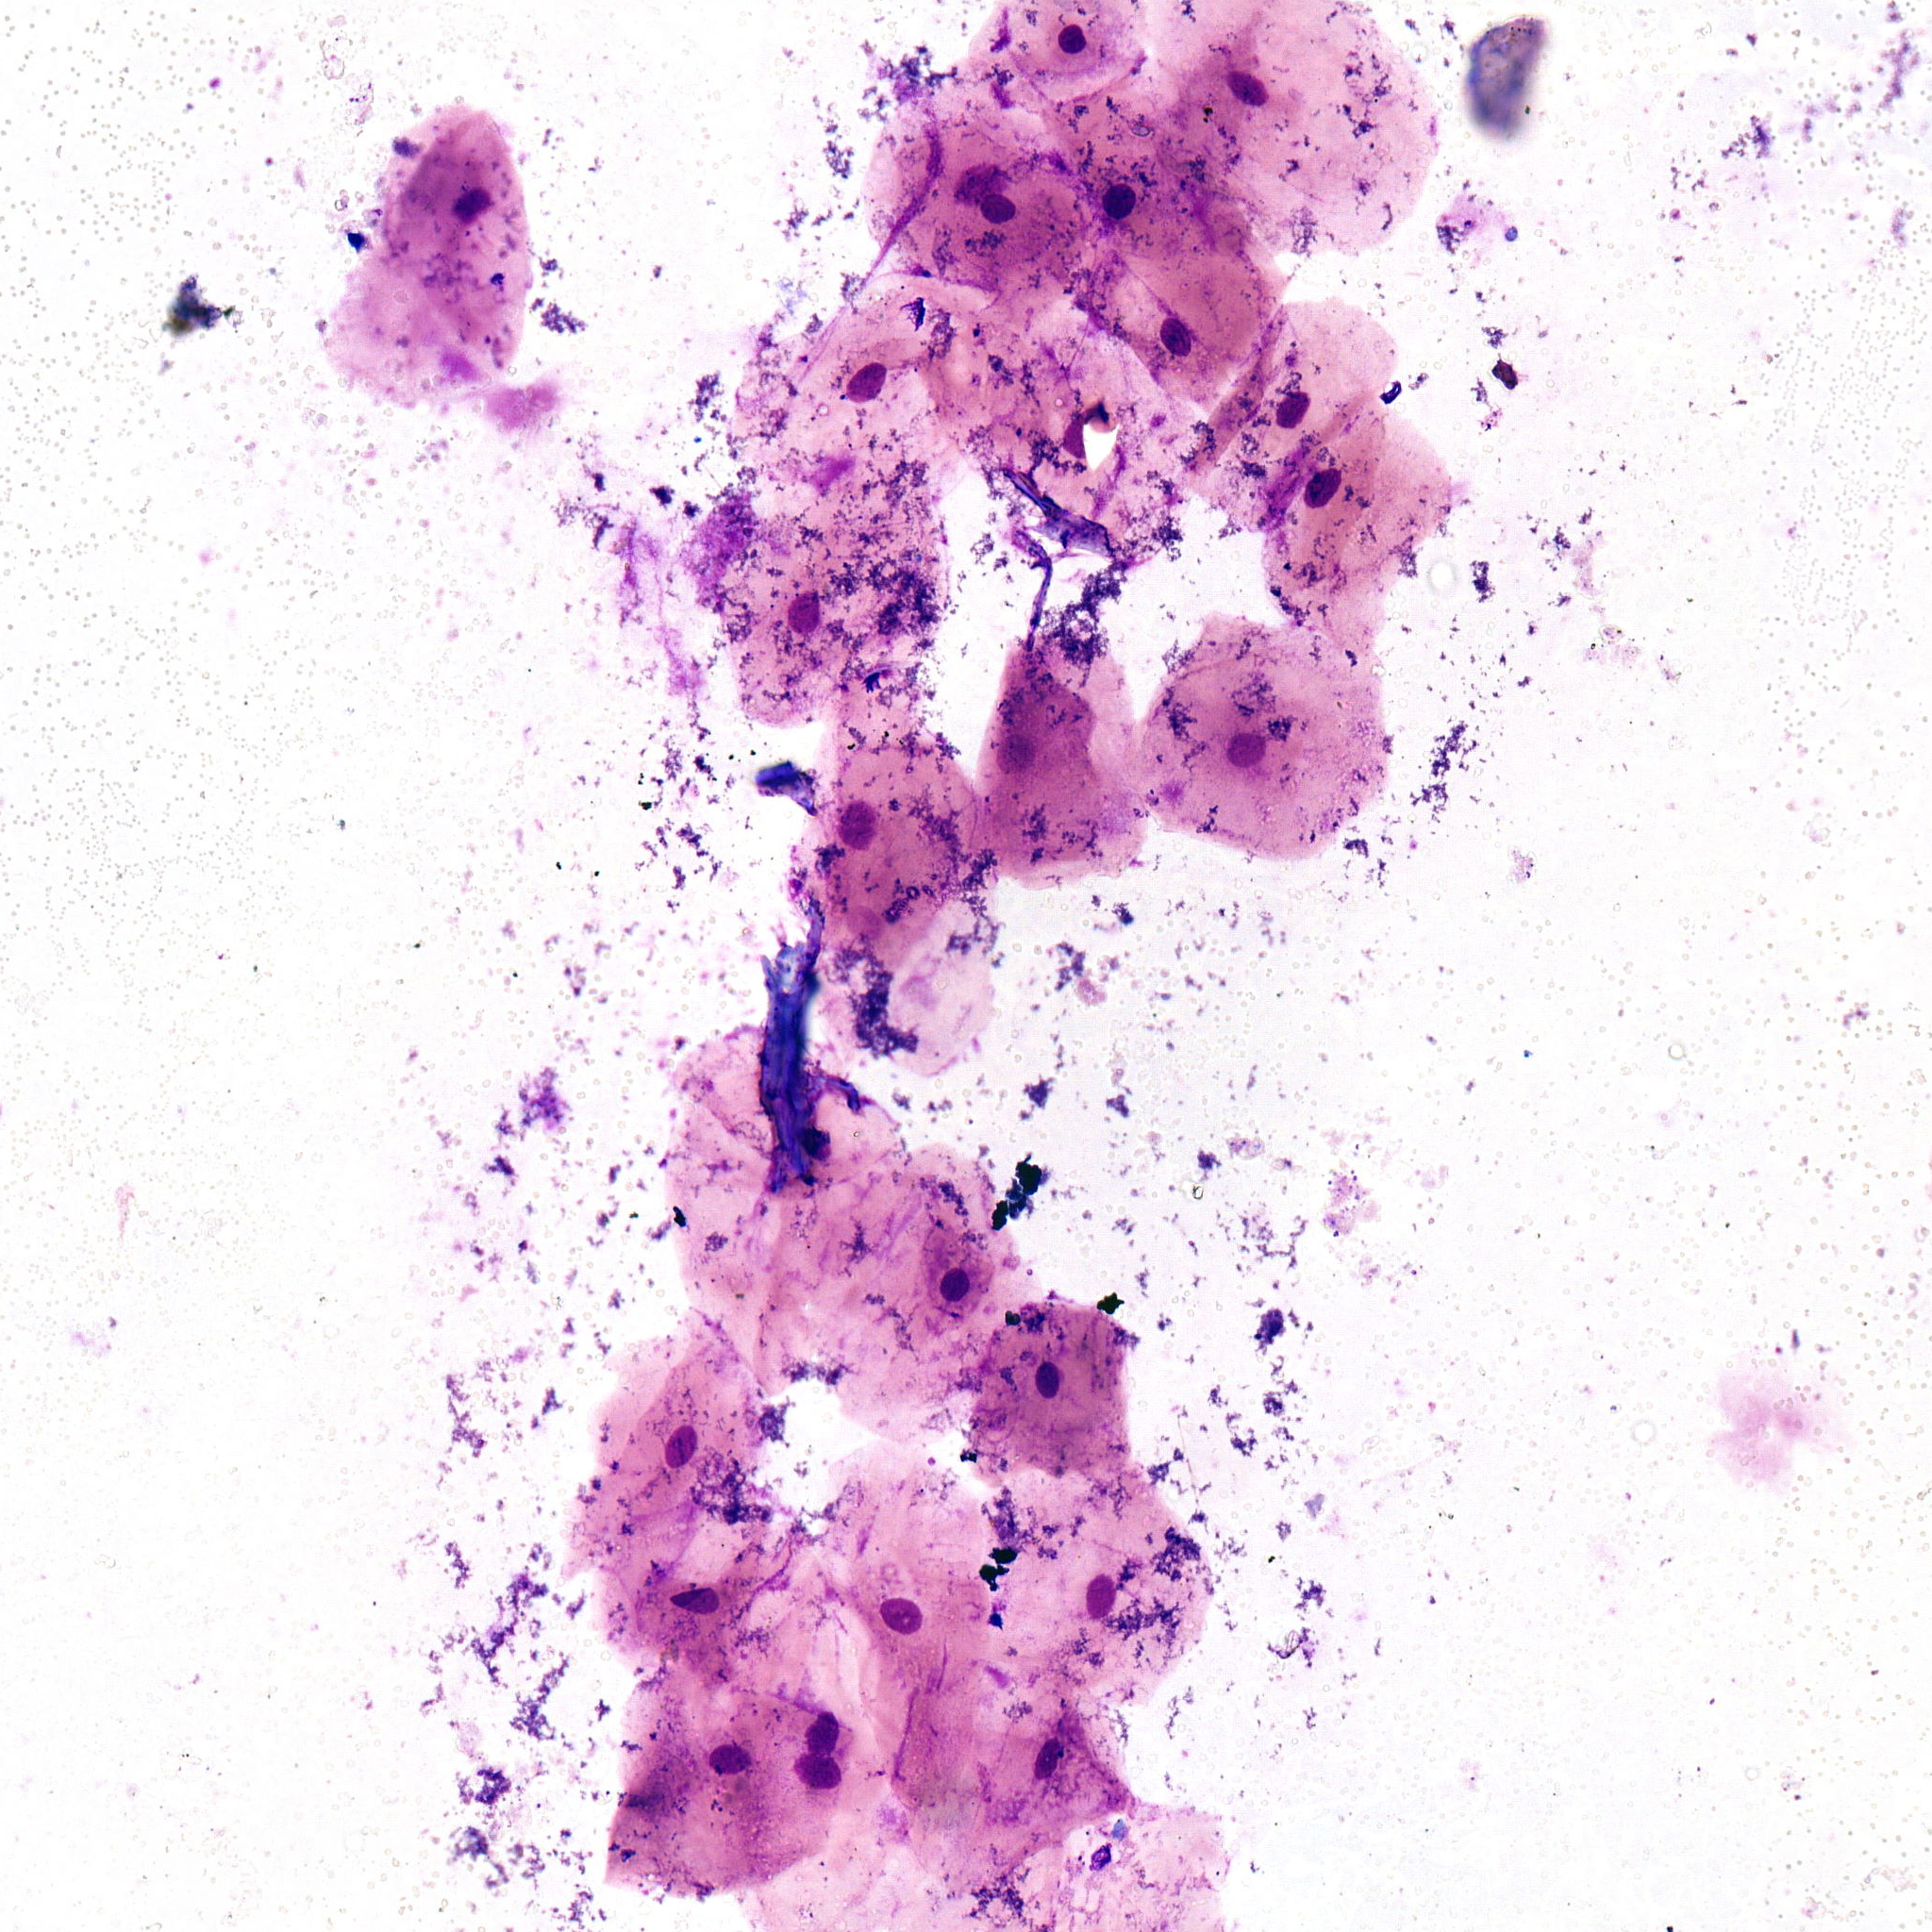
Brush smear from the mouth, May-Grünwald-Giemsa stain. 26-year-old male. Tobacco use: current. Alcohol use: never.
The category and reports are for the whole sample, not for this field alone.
The sample was graded category I on a scale from I to IV: normal or benign squamous epithelial cells, no cytological atypia.
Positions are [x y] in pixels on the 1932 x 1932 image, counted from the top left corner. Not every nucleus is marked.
Nuclei: [1072 39]; [1247 89]; [1119 201]; [472 206]; [997 209]; [1176 336]; [866 382]; [1292 409]; [1323 487]; [804 613]; [1246 749]; [1018 755]; [858 824]; [815 1142]; [955 1285]; [1048 1379]; [681 1446]; [1101 1597]; [694 1601]; [901 1616]; [822 1733]; [1049 1758]; [730 1758]; [817 1771]
Patient's initial cytology report: Normal.
Review of this slide: NILM.